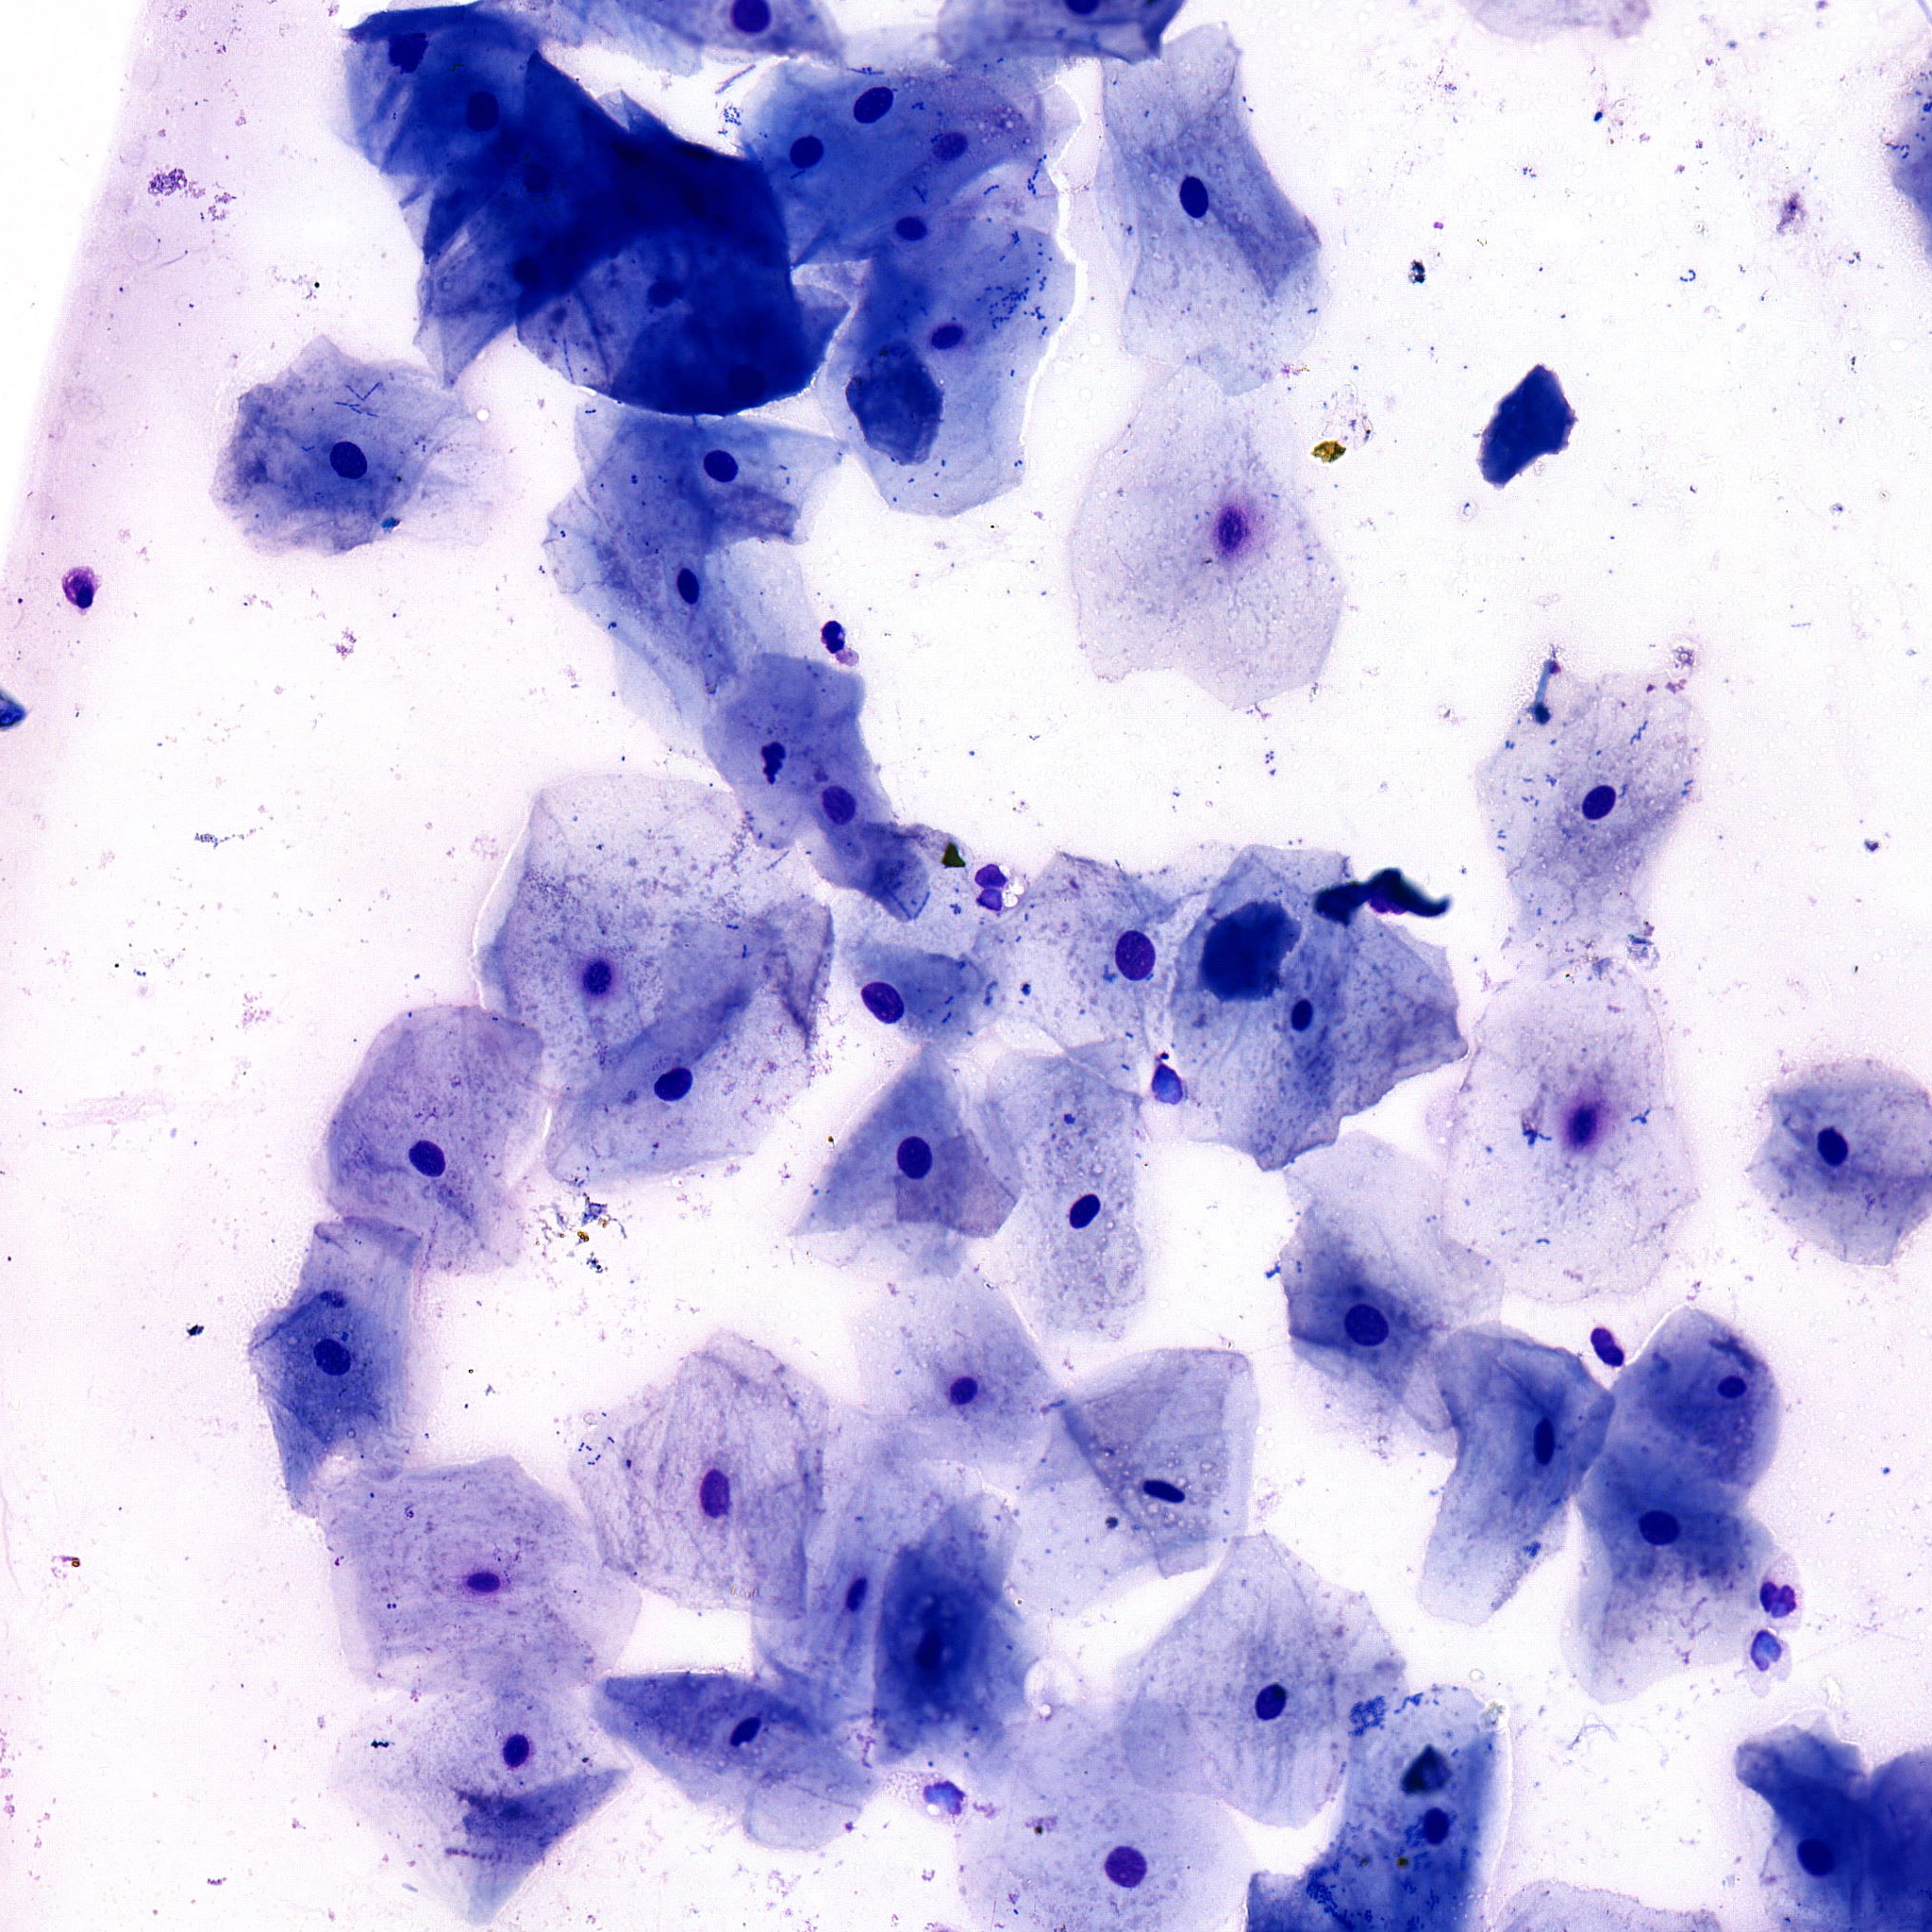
Oral exfoliative cytology (brush sample), Papanicolaou stain.
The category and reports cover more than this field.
Cytological category of the sample: I of IV, benign squamous cells without atypia.
Patient's initial cytology report: Normal.
Review of this slide: NILM.
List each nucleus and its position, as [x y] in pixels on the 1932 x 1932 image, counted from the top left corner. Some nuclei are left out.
Nuclei: [752 16]; [408 52]; [874 105]; [483 112]; [950 148]; [807 152]; [1195 198]; [912 229]; [526 274]; [663 294]; [947 336]; [746 382]; [349 460]; [720 466]; [1233 529]; [688 586]; [1599 803]; [839 806]; [1135 955]; [597 977]; [883 1002]; [1302 1016]; [674 1084]; [1584 1125]; [1832 1147]; [916 1158]; [427 1158]; [1084 1210]; [1366 1324]; [332 1357]; [1732 1387]; [964 1391]; [1544 1442]; [1164 1492]; [714 1493]; [1658 1527]; [483 1581]; [857 1594]; [930 1650]; [1271 1702]; [746 1732]; [517 1751]; [1436 1828]; [1817 1857]; [1125 1868]